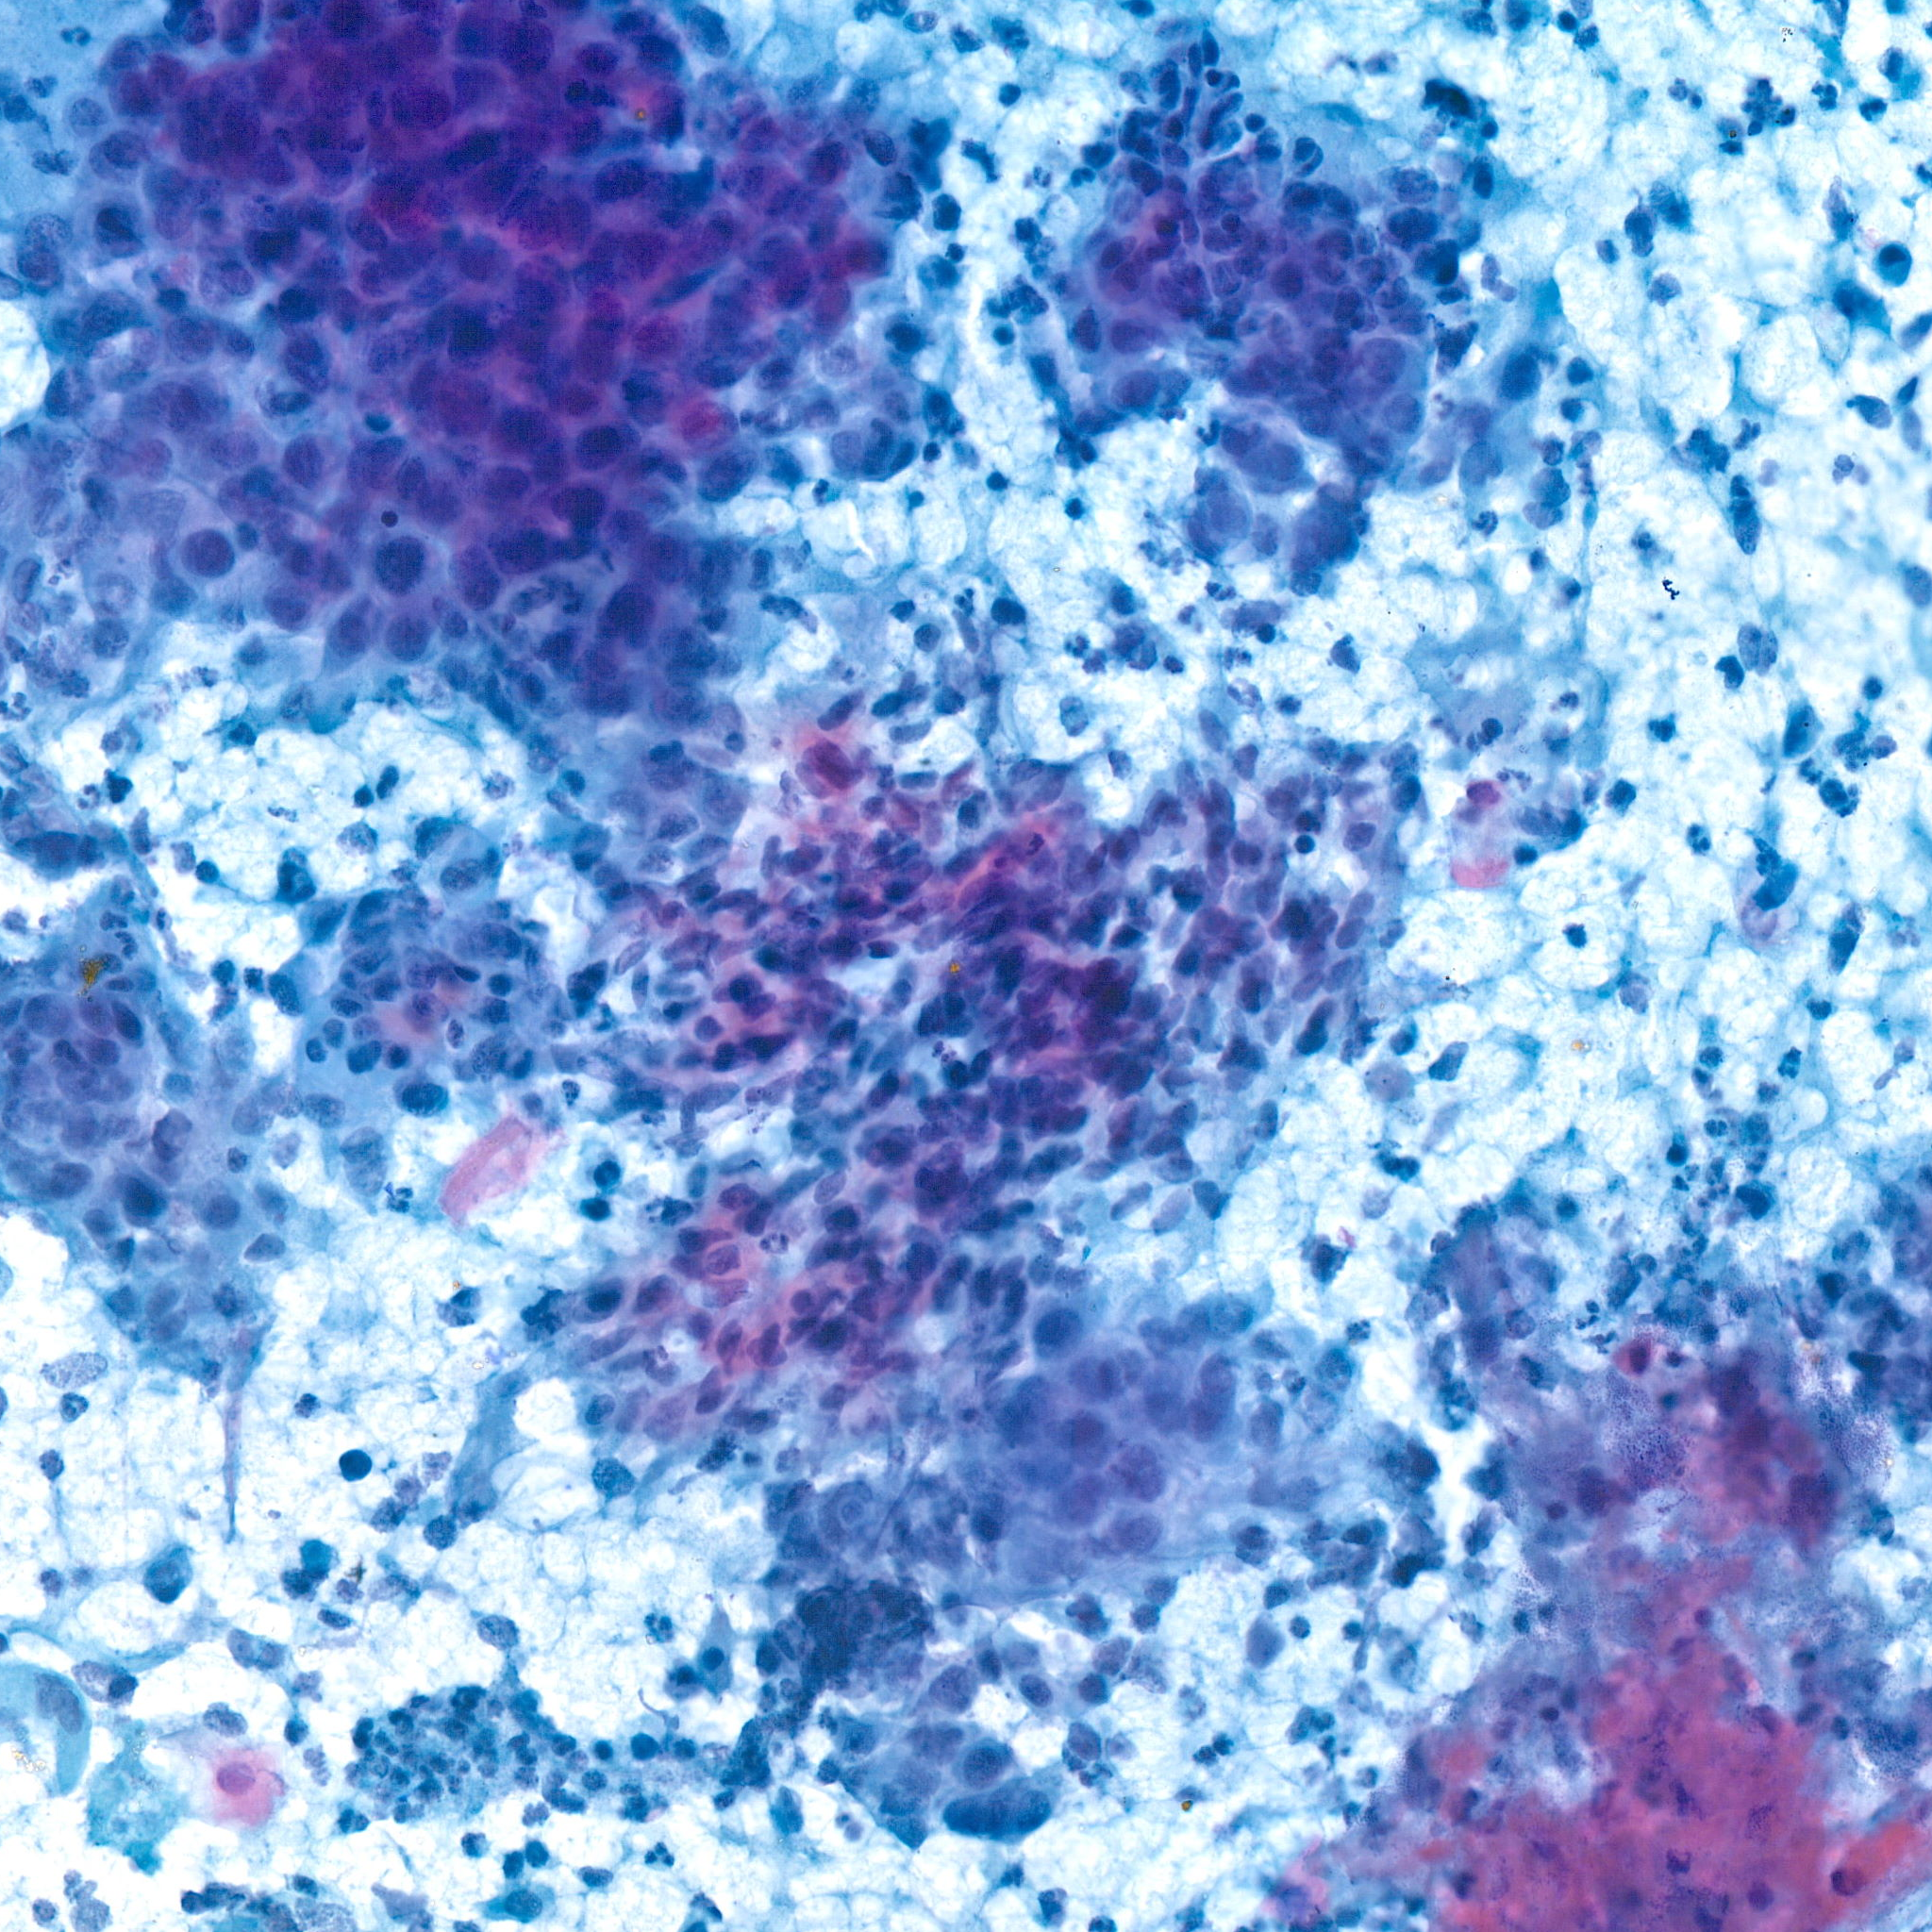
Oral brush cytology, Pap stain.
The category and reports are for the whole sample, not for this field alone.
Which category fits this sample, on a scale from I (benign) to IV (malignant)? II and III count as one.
Category IV: malignant cells.
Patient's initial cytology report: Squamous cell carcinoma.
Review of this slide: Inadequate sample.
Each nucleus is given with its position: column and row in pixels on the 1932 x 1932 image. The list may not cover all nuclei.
Nuclei: column 534, row 10; column 476, row 36; column 530, row 47; column 1210, row 50; column 1213, row 78; column 470, row 93; column 416, row 109; column 1255, row 123; column 880, row 149; column 1308, row 155; column 1176, row 156; column 1146, row 178; column 622, row 186; column 1416, row 189; column 1303, row 201; column 175, row 203; column 539, row 222; column 1232, row 223; column 575, row 226; column 1190, row 227; column 367, row 230; column 1415, row 230; column 1167, row 233; column 120, row 234; column 274, row 241; column 1334, row 245; column 1118, row 254; column 485, row 264; column 1438, row 265; column 1133, row 271; column 235, row 278; column 1287, row 282; column 296, row 306; column 345, row 310; column 1365, row 323; column 1086, row 330; column 601, row 336; column 475, row 340; column 190, row 342; column 396, row 351; column 307, row 363; column 466, row 407; column 1572, row 410; column 378, row 423; column 597, row 449; column 1552, row 451; column 305, row 460; column 376, row 465; column 411, row 479; column 508, row 486; column 438, row 504; column 583, row 506; column 247, row 537; column 524, row 552; column 209, row 554; column 664, row 558; column 302, row 559; column 401, row 567; column 337, row 572; column 477, row 578; column 1306, row 583; column 289, row 610; column 626, row 620; column 455, row 624; column 358, row 625; column 408, row 637; column 1492, row 730; column 1245, row 761; column 1484, row 794; column 1360, row 837; column 1247, row 853; column 1480, row 873; column 873, row 910; column 1349, row 933; column 497, row 941; column 771, row 958; column 423, row 978; column 501, row 985; column 744, row 989; column 387, row 990; column 758, row 1006; column 348, row 1007; column 426, row 1011; column 495, row 1012; column 46, row 1020; column 129, row 1025; column 709, row 1029; column 841, row 1033; column 455, row 1034; column 769, row 1047; column 104, row 1051; column 398, row 1056; column 725, row 1056; column 364, row 1057; column 690, row 1058; column 522, row 1064; column 882, row 1091; column 425, row 1101; column 173, row 1138; column 890, row 1148; column 238, row 1160; column 697, row 1181; column 69, row 1183; column 942, row 1187; column 830, row 1188; column 738, row 1197; column 141, row 1200; column 220, row 1210; column 757, row 1216; column 842, row 1218; column 695, row 1242; column 265, row 1247; column 833, row 1252; column 724, row 1259; column 923, row 1262; column 725, row 1293; column 657, row 1294; column 804, row 1302; column 865, row 1304; column 700, row 1327; column 1057, row 1334; column 768, row 1345; column 730, row 1349; column 1098, row 1382; column 835, row 1397; column 599, row 1410; column 1142, row 1471; column 1140, row 1536; column 1034, row 1690; column 235, row 1779